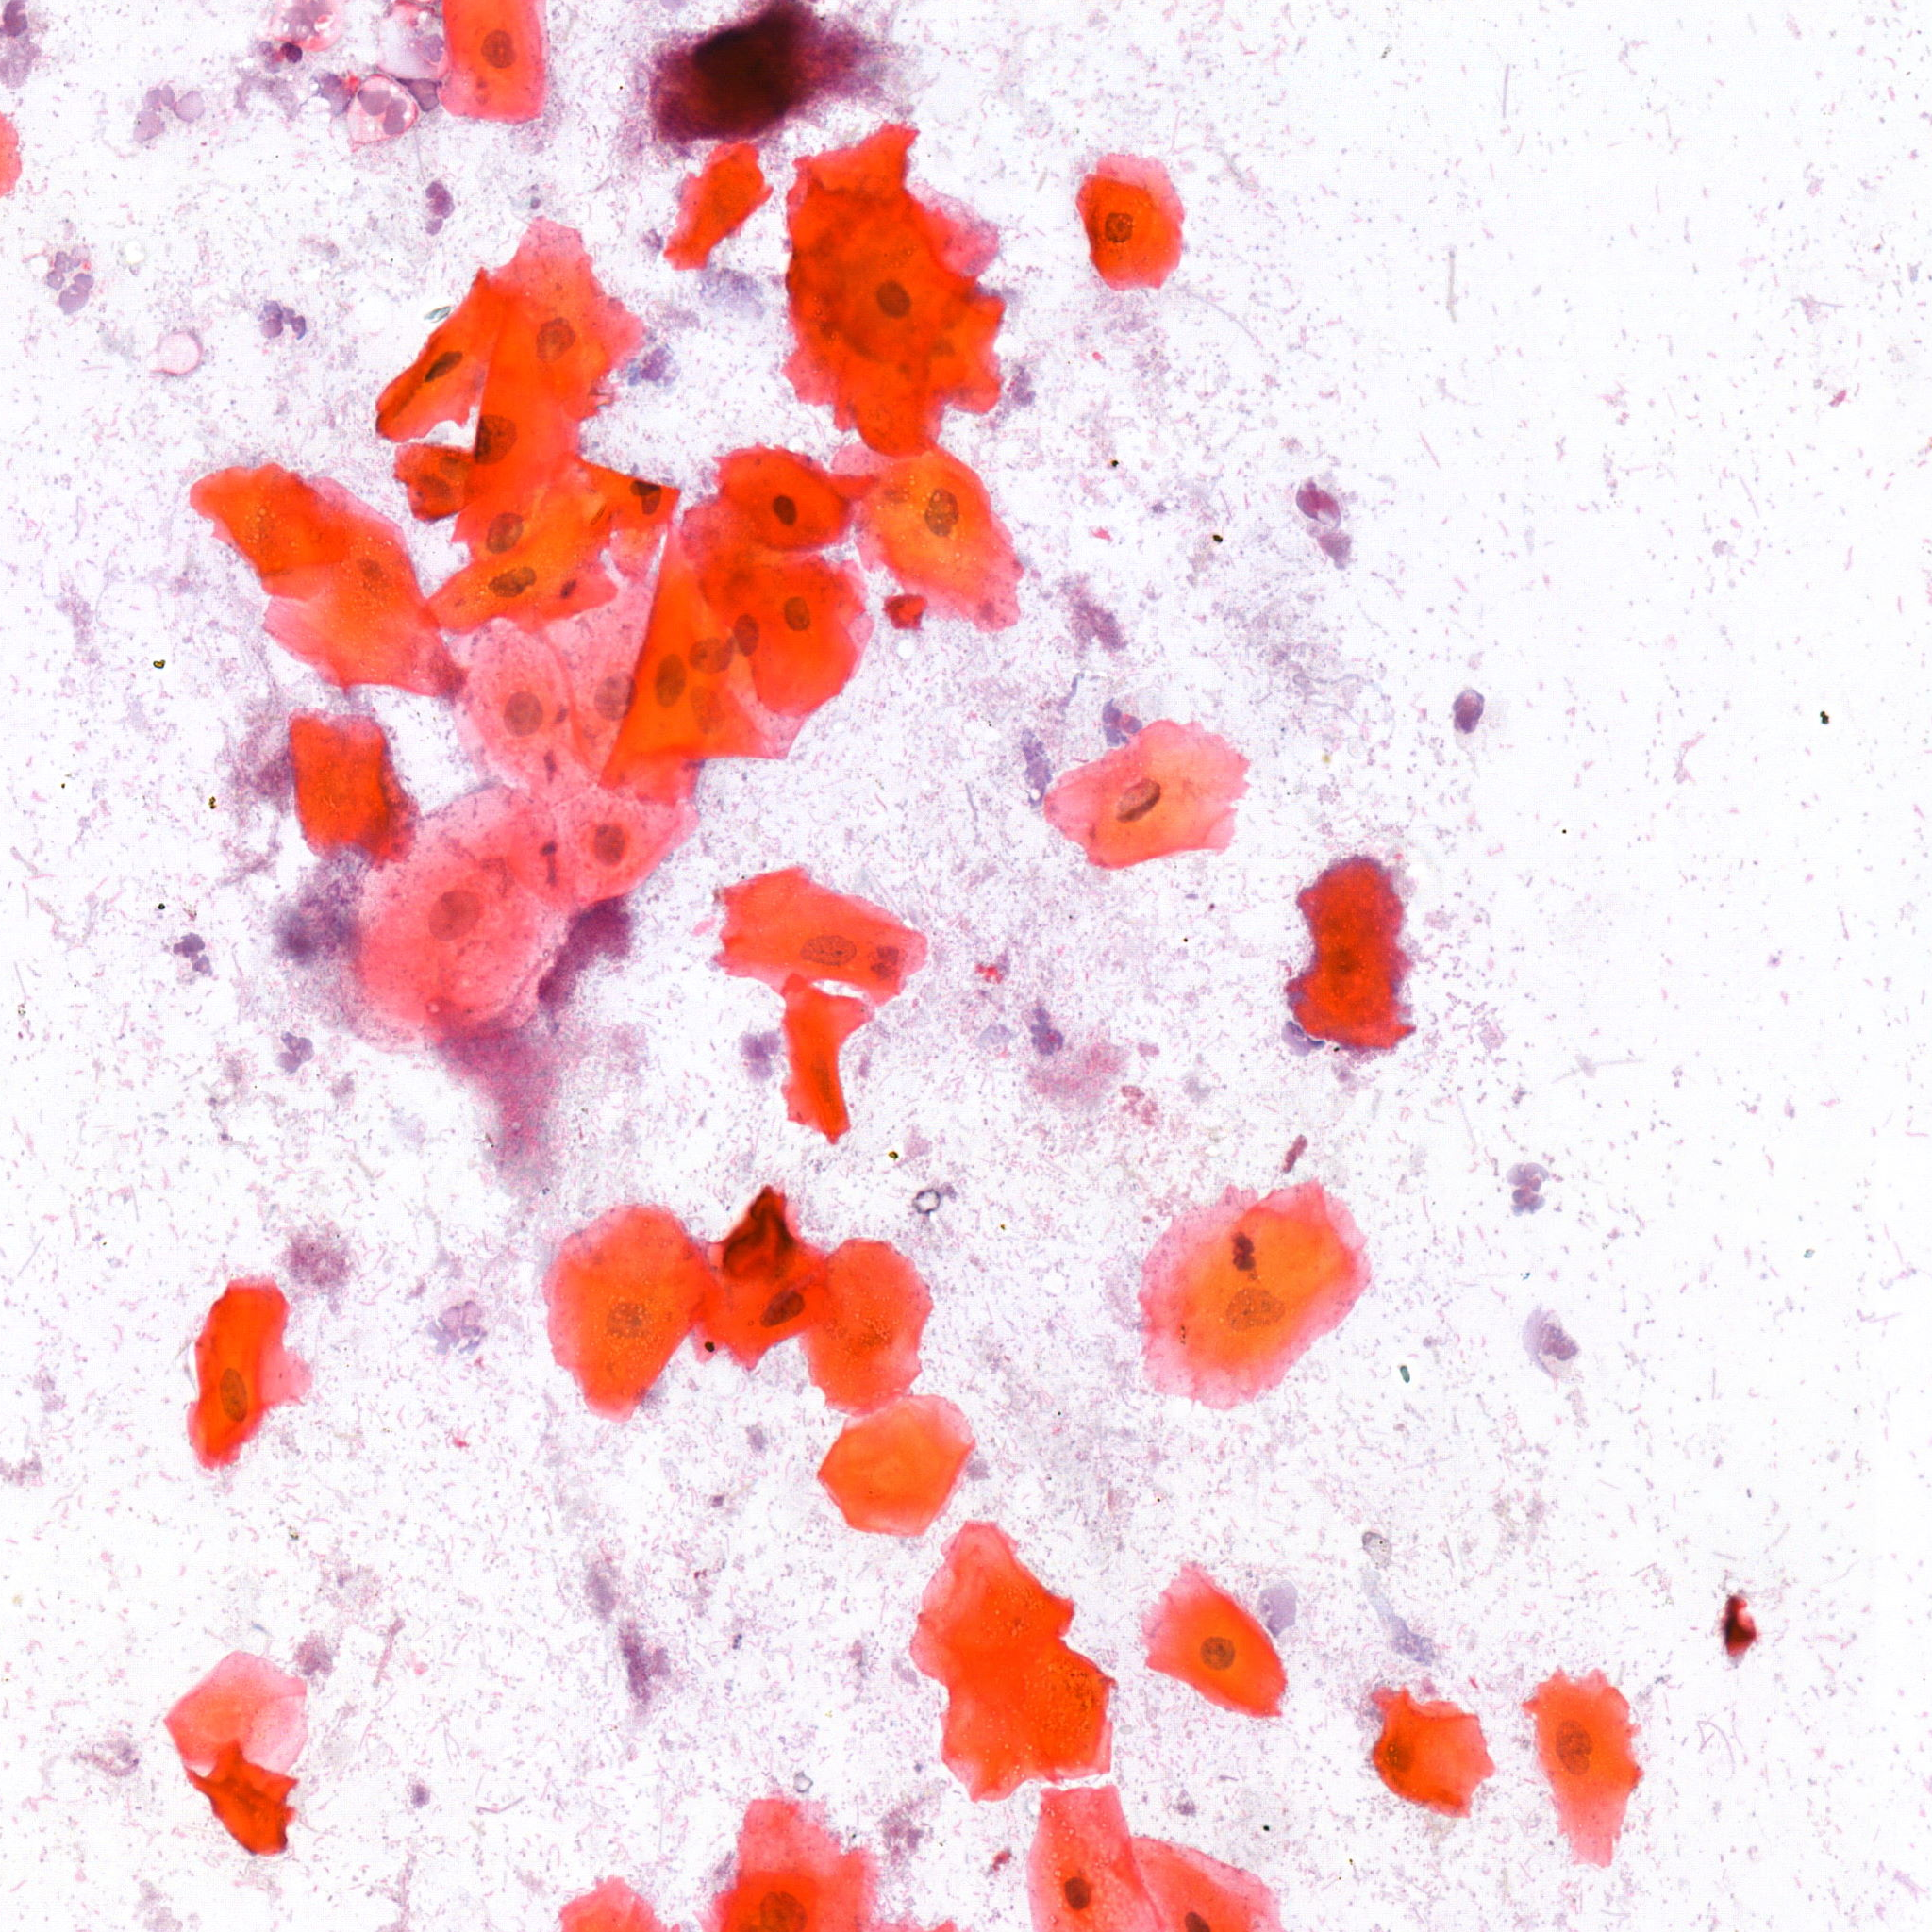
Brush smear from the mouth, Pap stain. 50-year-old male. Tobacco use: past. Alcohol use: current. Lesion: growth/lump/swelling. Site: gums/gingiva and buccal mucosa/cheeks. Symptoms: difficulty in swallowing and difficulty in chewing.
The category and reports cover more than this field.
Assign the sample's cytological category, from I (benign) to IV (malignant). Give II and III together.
Category I: benign squamous cells without atypia.
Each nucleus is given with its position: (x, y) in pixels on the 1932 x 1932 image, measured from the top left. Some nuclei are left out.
Nuclei: (500, 49); (1121, 228); (895, 300); (556, 340); (497, 439); (651, 501); (785, 511); (943, 512); (504, 533); (370, 569); (513, 582); (798, 615); (747, 635); (709, 655); (671, 681); (616, 696); (708, 709); (523, 716); (1136, 801); (611, 844); (454, 915); (827, 949); (782, 1308); (1257, 1310); (627, 1321); (234, 1395); (1218, 1653); (1574, 1748); (1400, 1756); (1077, 1894); (784, 1912); (1196, 1922)
First report, for the patient: Focal dense lymphocytic infiltrate with fibrosis.
Second report, for this slide: Normal, cluster.